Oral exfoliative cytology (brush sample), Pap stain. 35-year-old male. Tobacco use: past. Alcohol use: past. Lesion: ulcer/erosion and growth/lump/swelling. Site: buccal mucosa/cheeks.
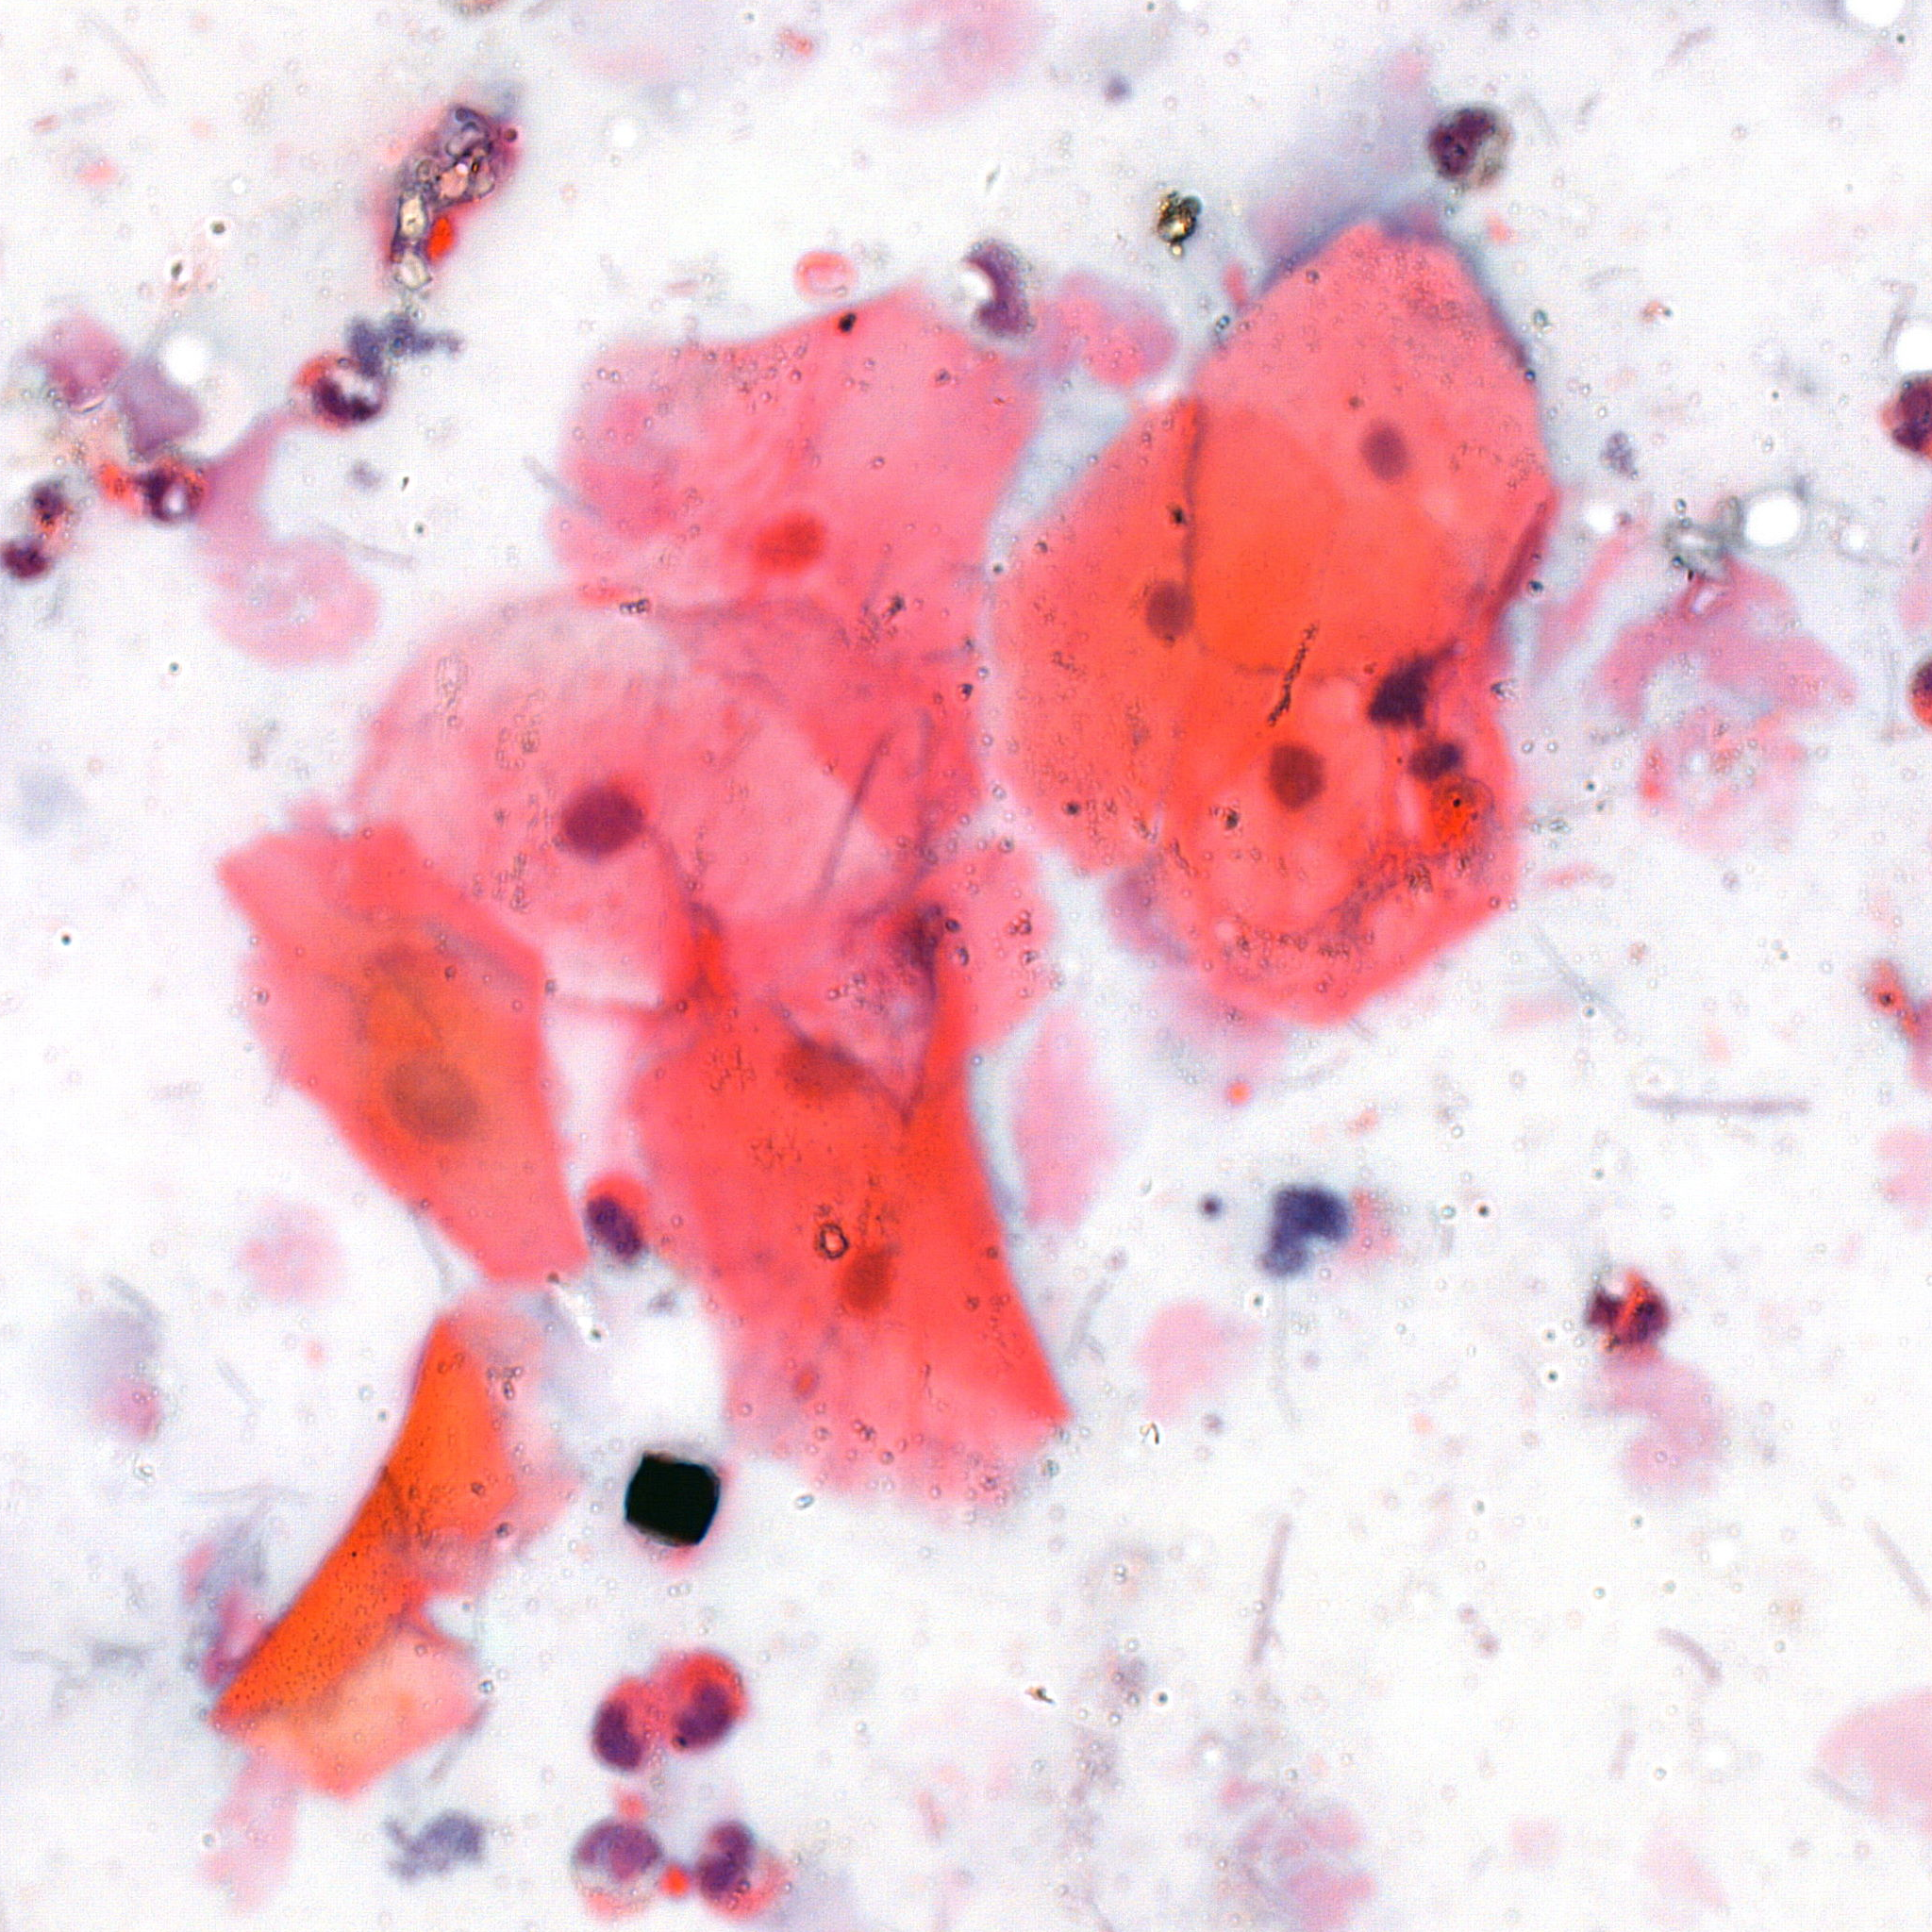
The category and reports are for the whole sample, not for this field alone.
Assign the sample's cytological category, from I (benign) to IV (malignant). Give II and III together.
Category I: normal or benign squamous epithelial cells, no cytological atypia.
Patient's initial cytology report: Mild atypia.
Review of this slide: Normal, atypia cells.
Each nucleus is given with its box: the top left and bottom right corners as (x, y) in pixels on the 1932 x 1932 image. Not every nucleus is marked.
Nuclei: (1360, 424), (1410, 480); (756, 514), (824, 575); (1143, 580), (1192, 642); (1267, 743), (1324, 810); (557, 779), (646, 858); (776, 1040), (864, 1108); (382, 1052), (482, 1142); (844, 1242), (892, 1309)